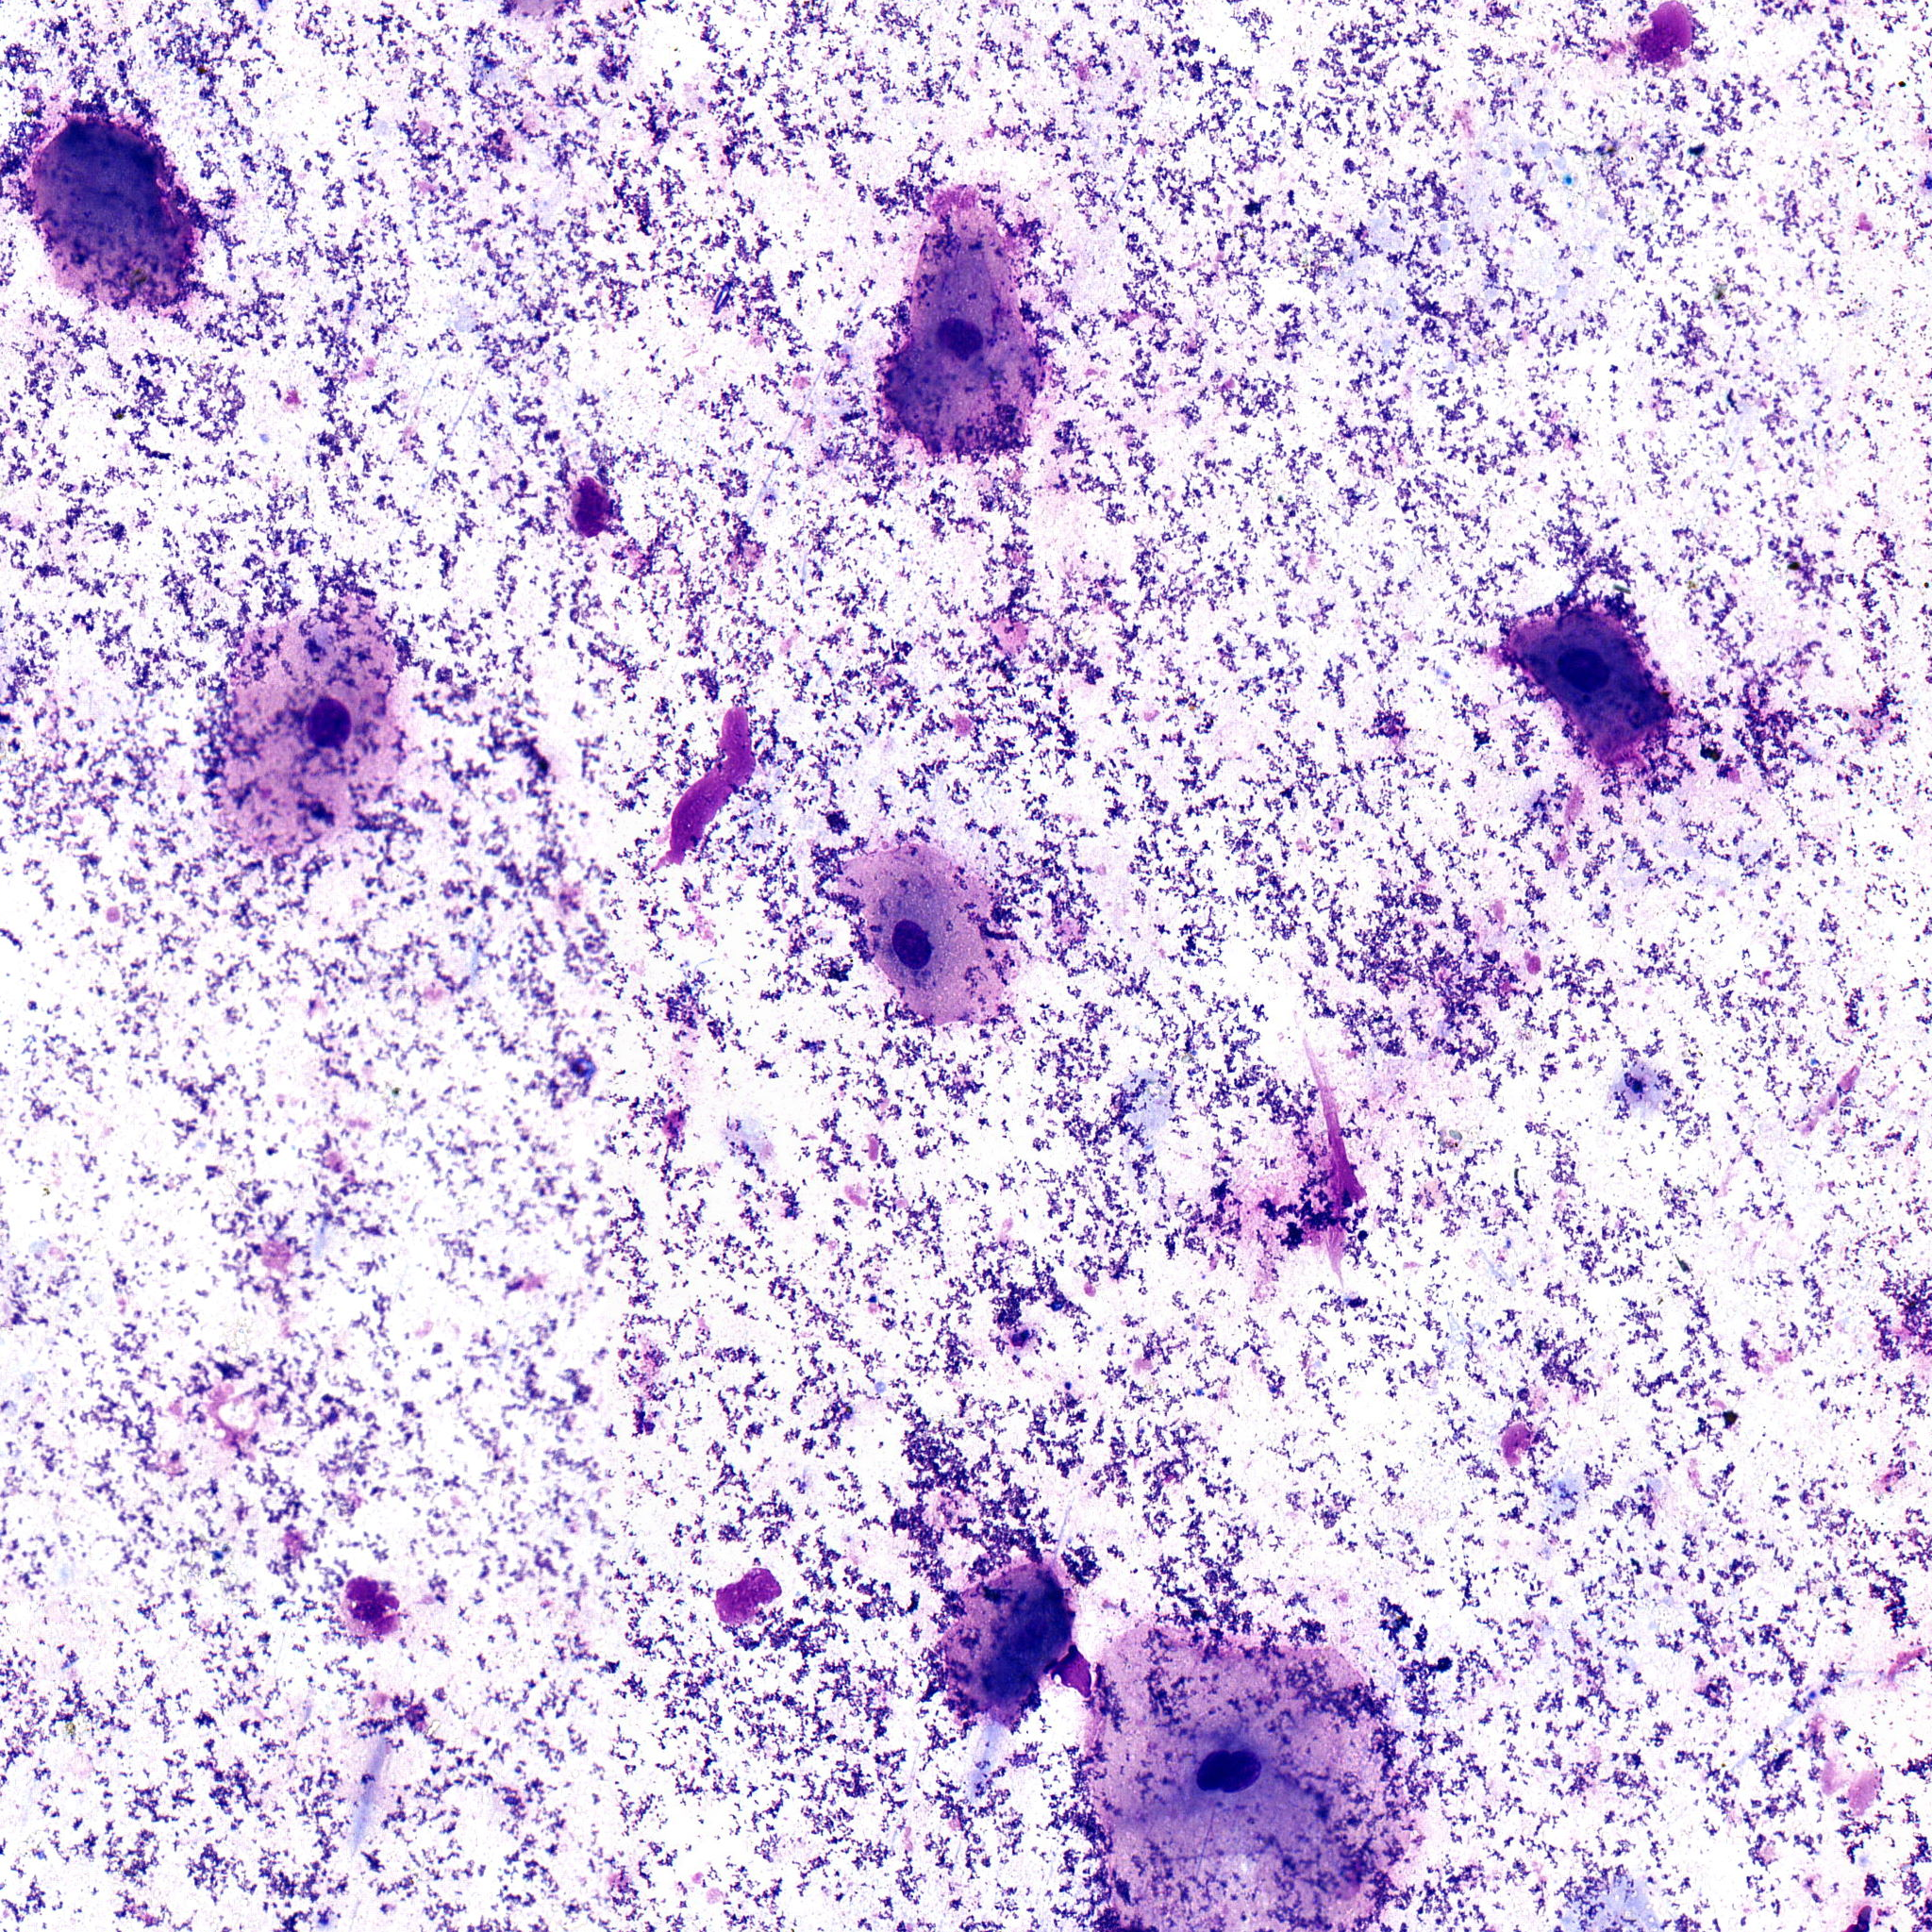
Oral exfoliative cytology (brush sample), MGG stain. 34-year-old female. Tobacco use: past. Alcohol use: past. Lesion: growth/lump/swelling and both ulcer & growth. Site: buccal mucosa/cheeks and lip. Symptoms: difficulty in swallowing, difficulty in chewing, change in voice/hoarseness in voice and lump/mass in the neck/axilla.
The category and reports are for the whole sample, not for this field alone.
Cytological category of the sample: I of IV, normal or benign squamous epithelial cells, no cytological atypia.
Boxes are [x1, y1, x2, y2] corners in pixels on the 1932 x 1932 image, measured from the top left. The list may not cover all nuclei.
Nuclei: [937, 317, 982, 360]; [1558, 651, 1610, 691]; [308, 698, 349, 747]; [891, 921, 931, 969]; [1196, 1749, 1260, 1792]
Original report on the patient: Normal.
Later read of this slide: Normal.